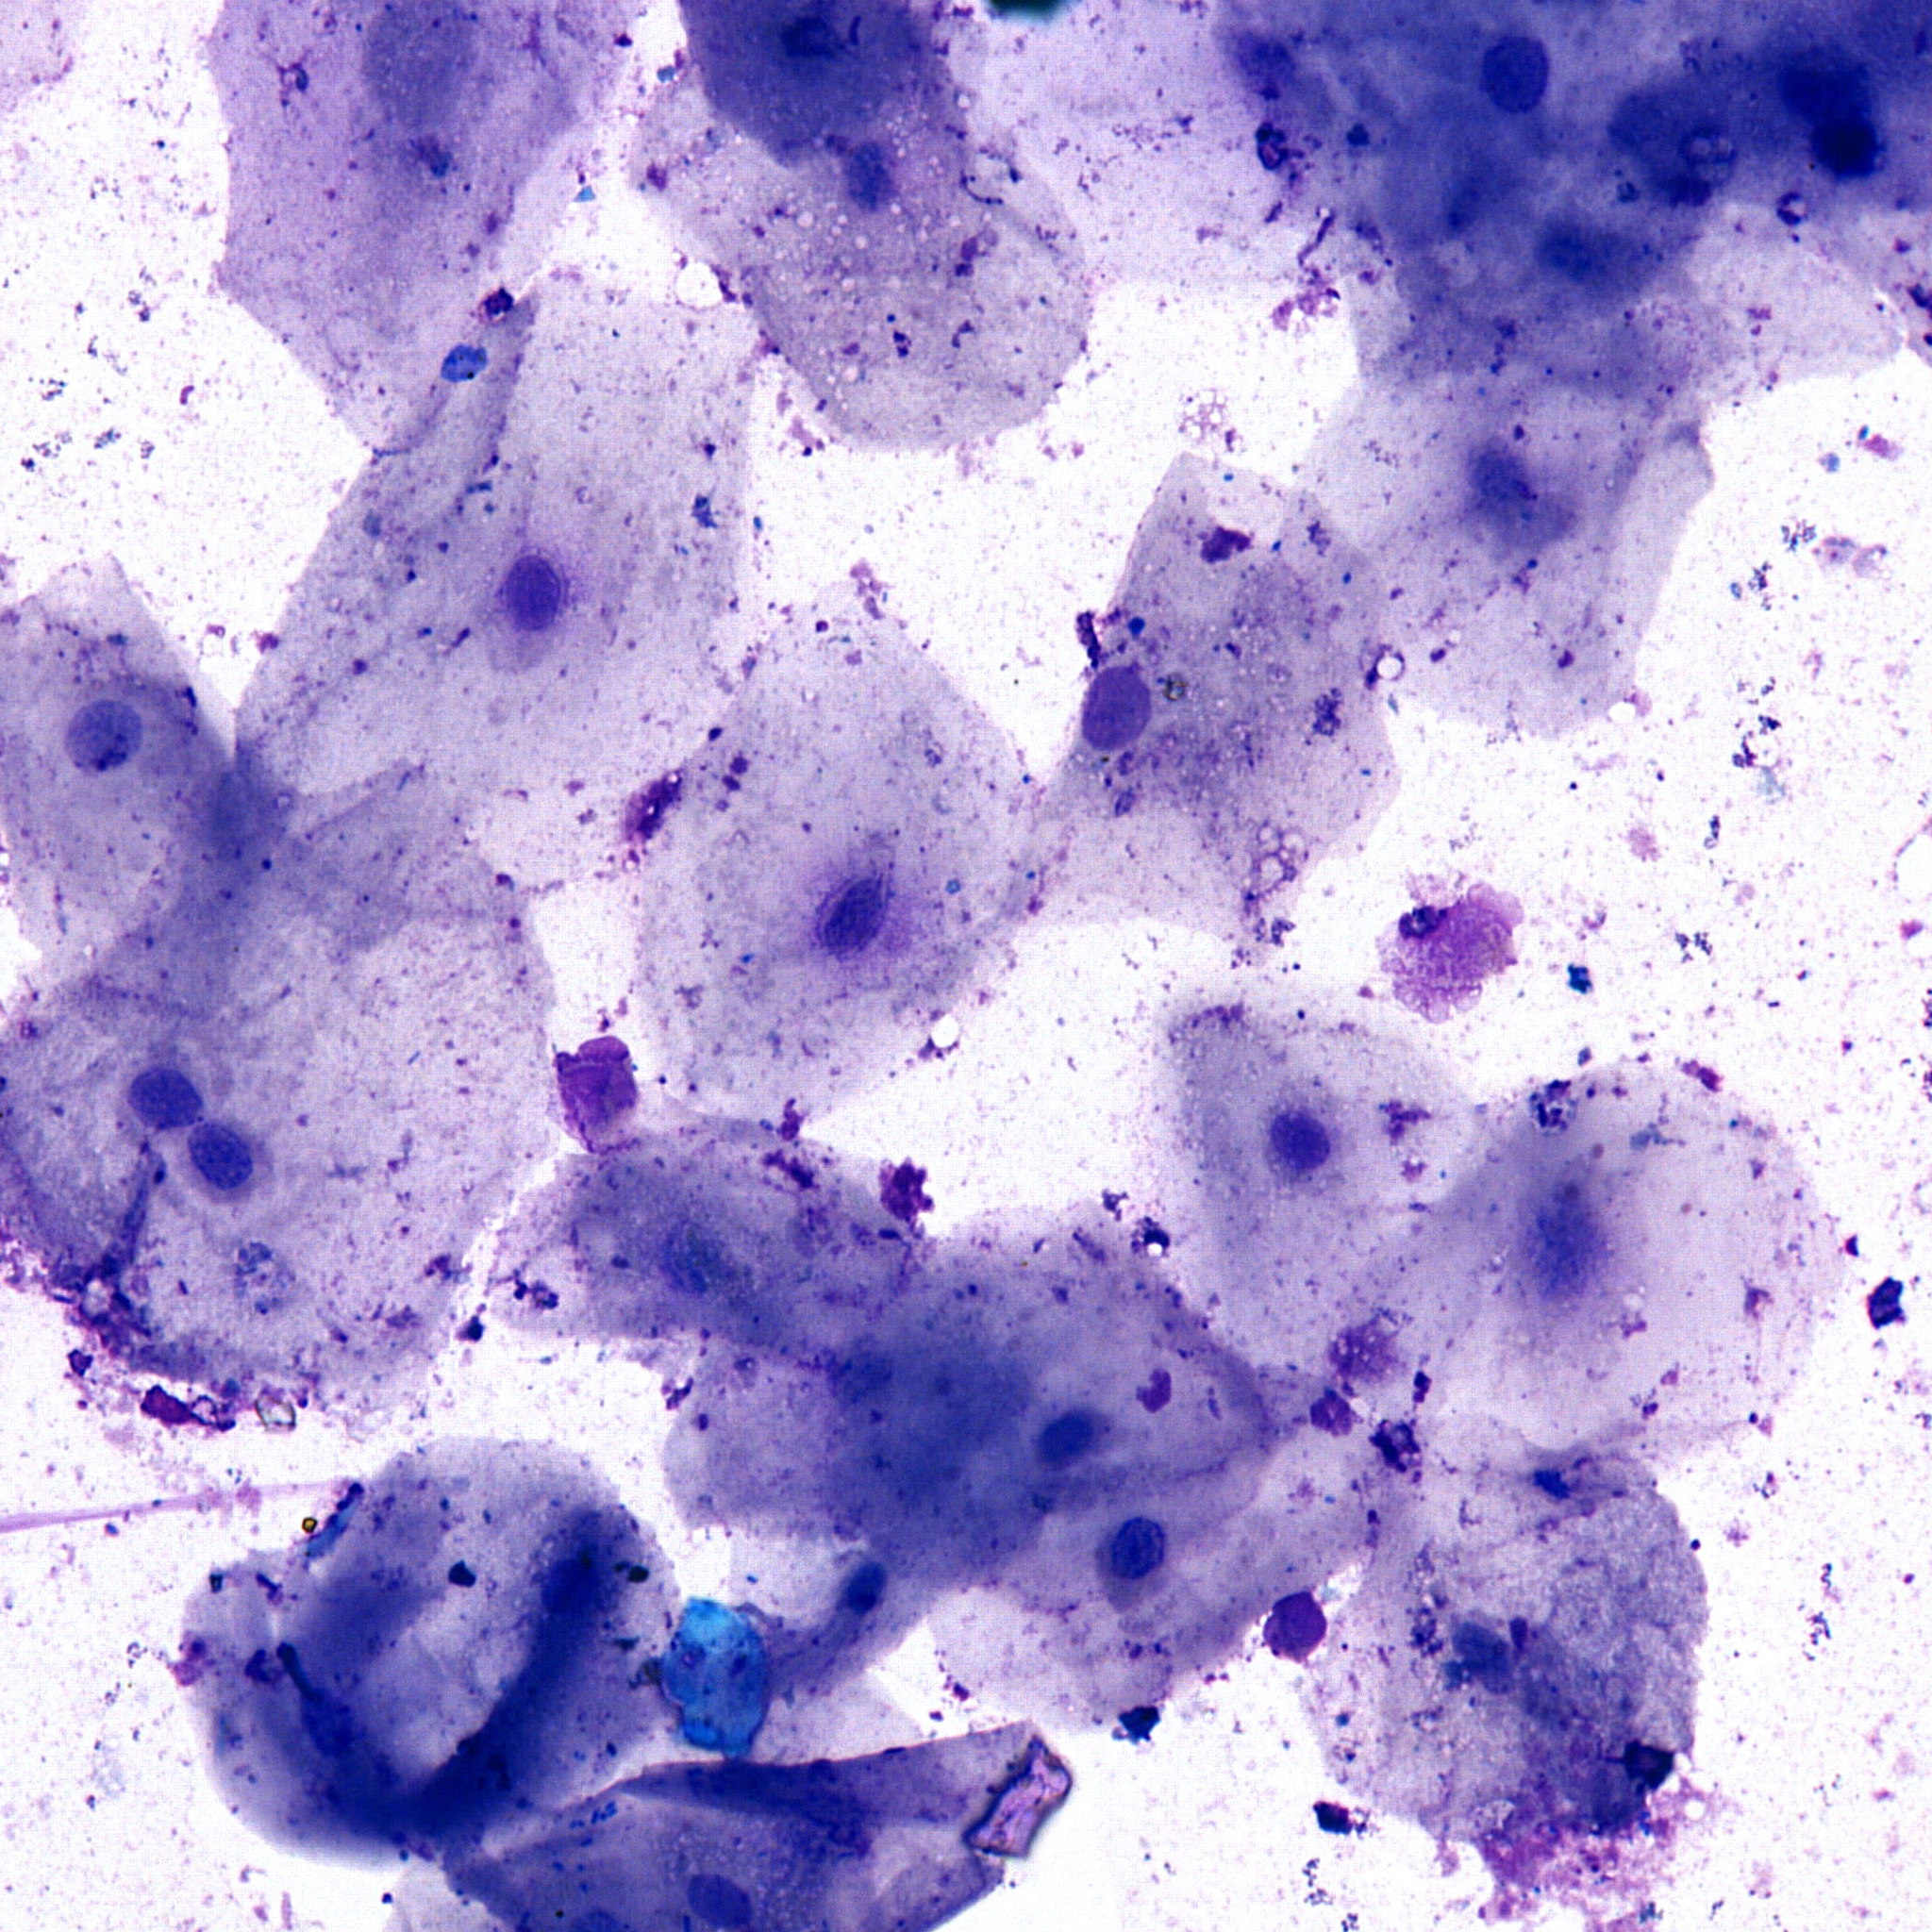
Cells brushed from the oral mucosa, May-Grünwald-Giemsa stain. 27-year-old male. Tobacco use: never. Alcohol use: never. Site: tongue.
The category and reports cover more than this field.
The sample was graded category I on a scale from I to IV: normal or benign squamous epithelial cells, no cytological atypia.
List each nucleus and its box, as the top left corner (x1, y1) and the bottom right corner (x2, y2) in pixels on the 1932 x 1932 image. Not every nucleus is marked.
Nuclei: x1=781, y1=13, x2=845, y2=58; x1=1480, y1=37, x2=1545, y2=112; x1=839, y1=138, x2=896, y2=209; x1=504, y1=558, x2=560, y2=632; x1=1084, y1=667, x2=1153, y2=750; x1=65, y1=702, x2=139, y2=775; x1=824, y1=877, x2=882, y2=951; x1=127, y1=1069, x2=201, y2=1129; x1=1268, y1=1109, x2=1331, y2=1177; x1=189, y1=1124, x2=253, y2=1189; x1=1530, y1=1186, x2=1600, y2=1302; x1=1035, y1=1408, x2=1105, y2=1471; x1=1111, y1=1519, x2=1166, y2=1579; x1=841, y1=1563, x2=885, y2=1615; x1=1454, y1=1624, x2=1514, y2=1694; x1=686, y1=1875, x2=752, y2=1929
Patient's initial cytology report: Normal.
Review of this slide: NILM.